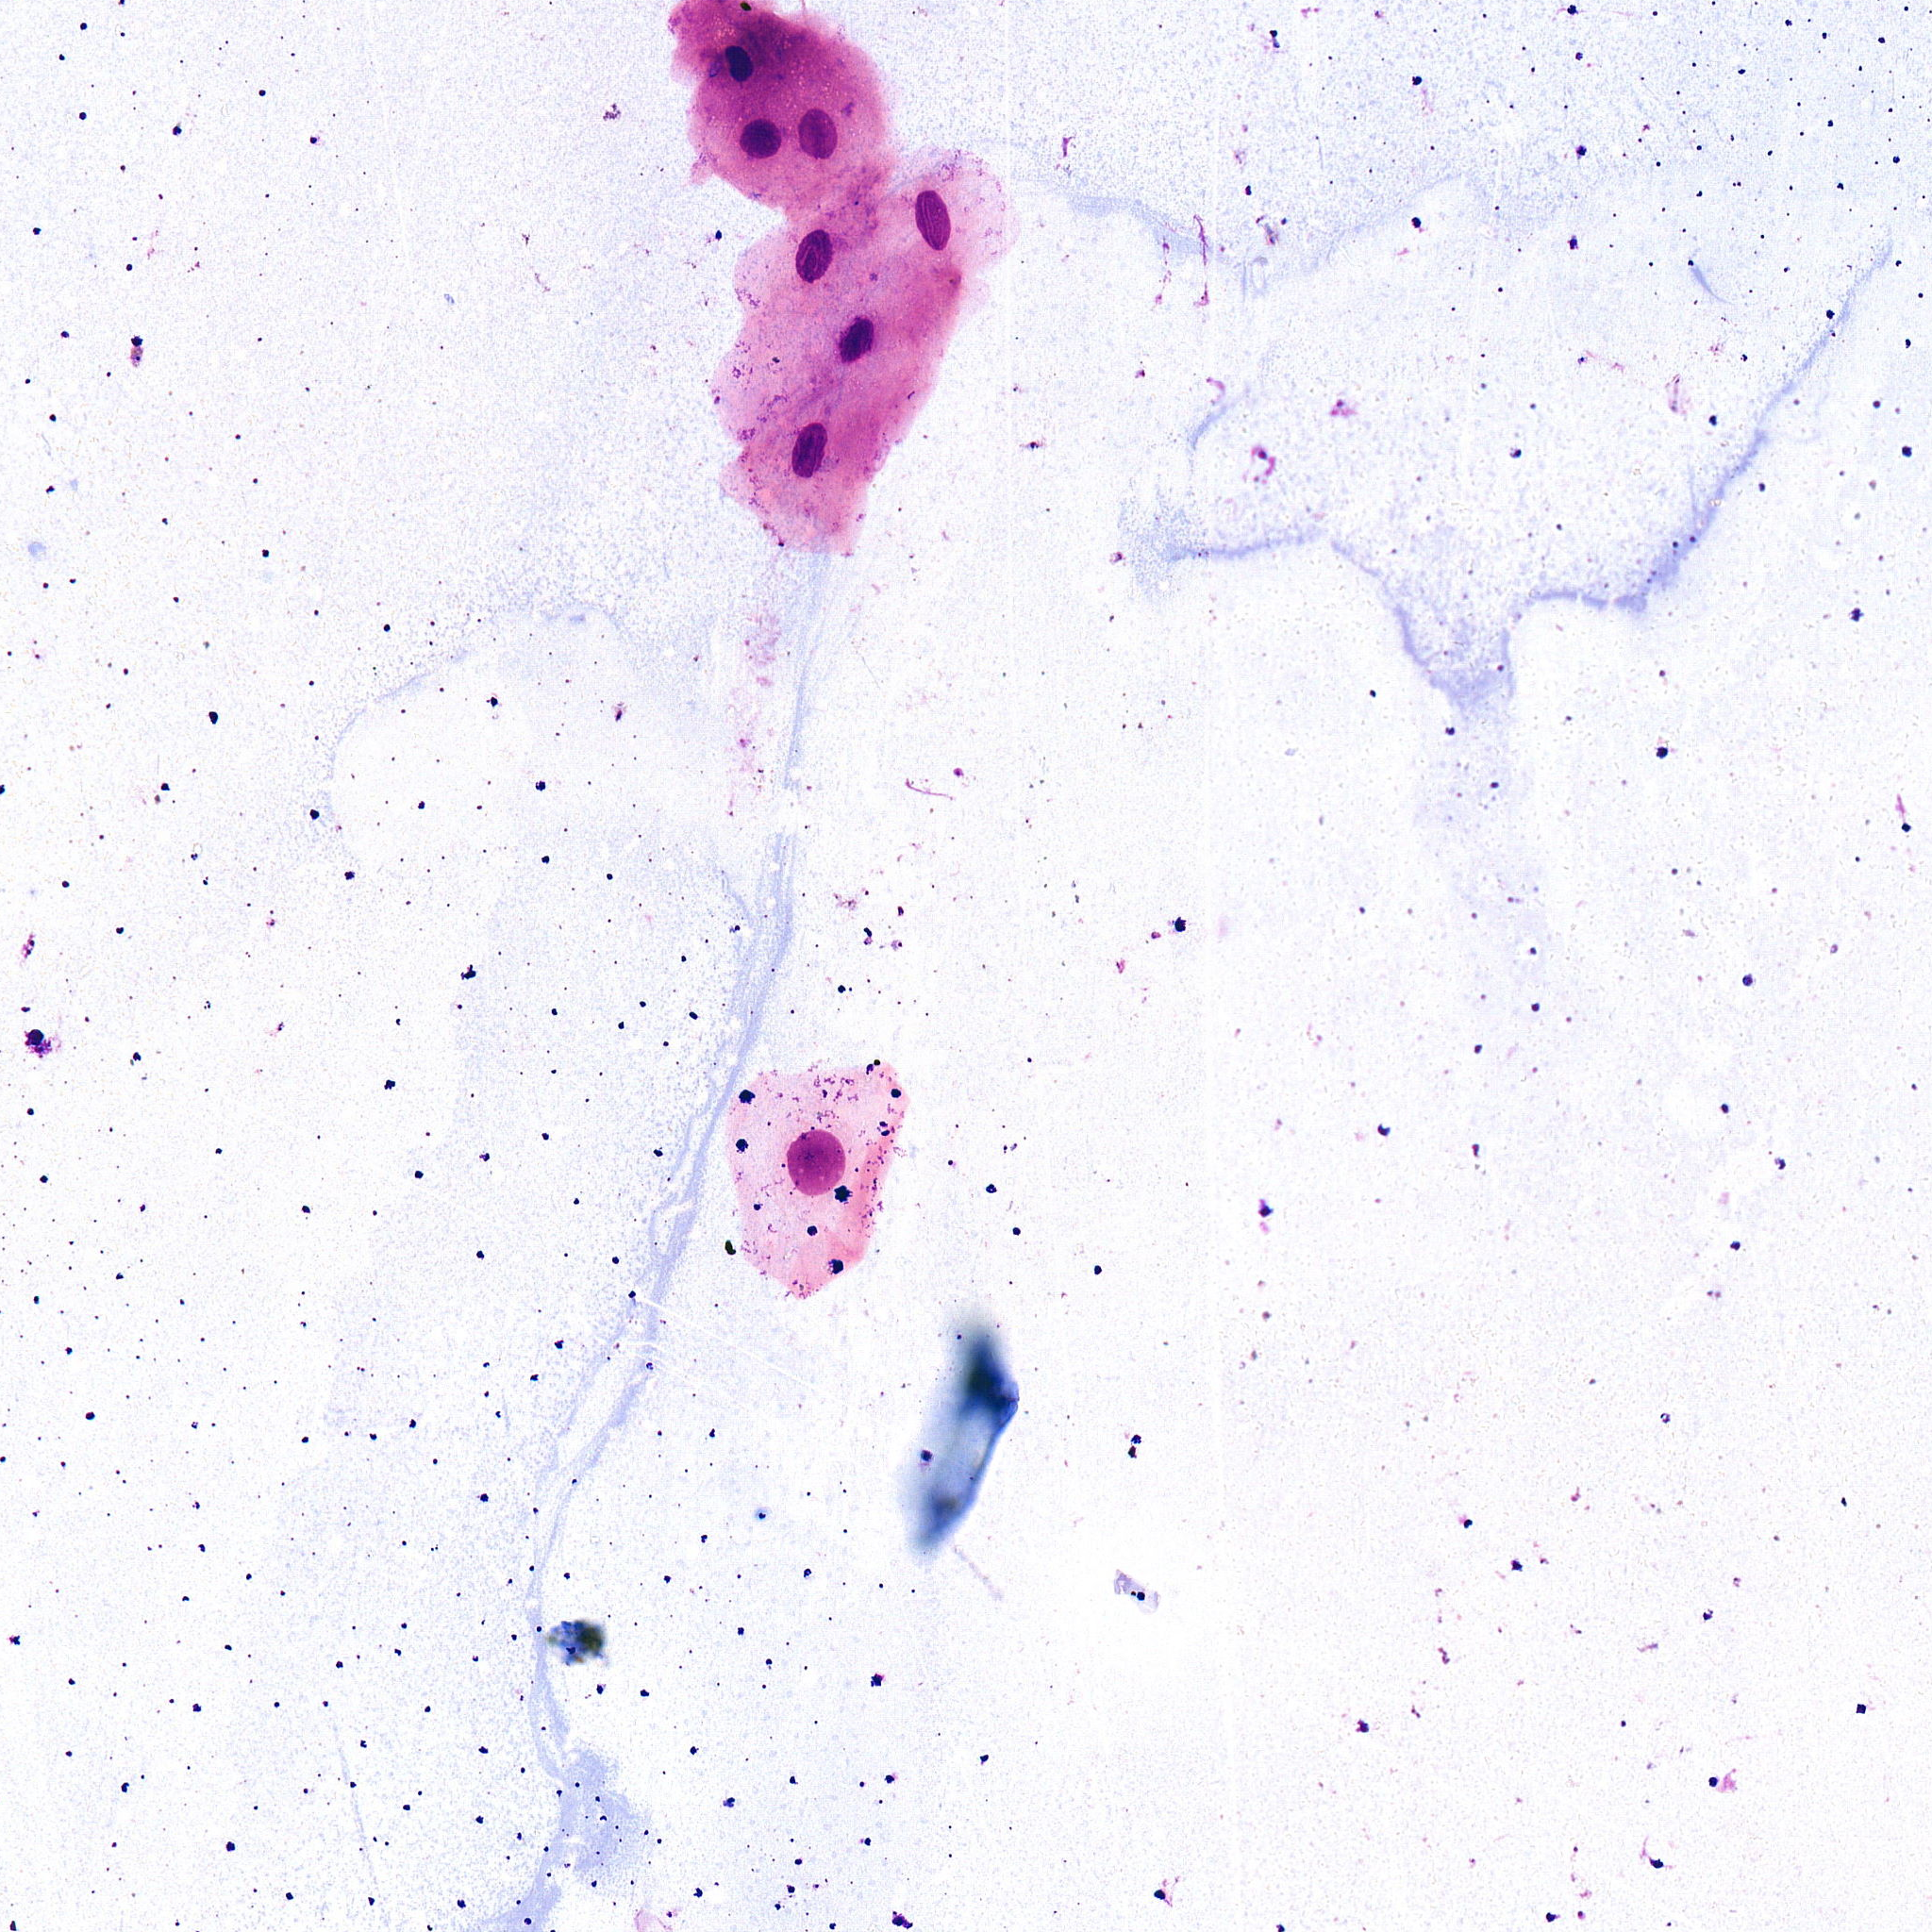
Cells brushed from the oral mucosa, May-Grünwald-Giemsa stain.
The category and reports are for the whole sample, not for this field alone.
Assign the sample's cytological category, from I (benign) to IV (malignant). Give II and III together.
Category I: benign squamous cells without atypia.
First report, for the patient: Normal.
Second report, for this slide: Normal.
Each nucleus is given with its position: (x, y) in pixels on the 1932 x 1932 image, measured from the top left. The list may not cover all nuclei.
Nuclei: (739, 64); (818, 133); (760, 139); (933, 220); (813, 257); (858, 341); (808, 450); (817, 1163)